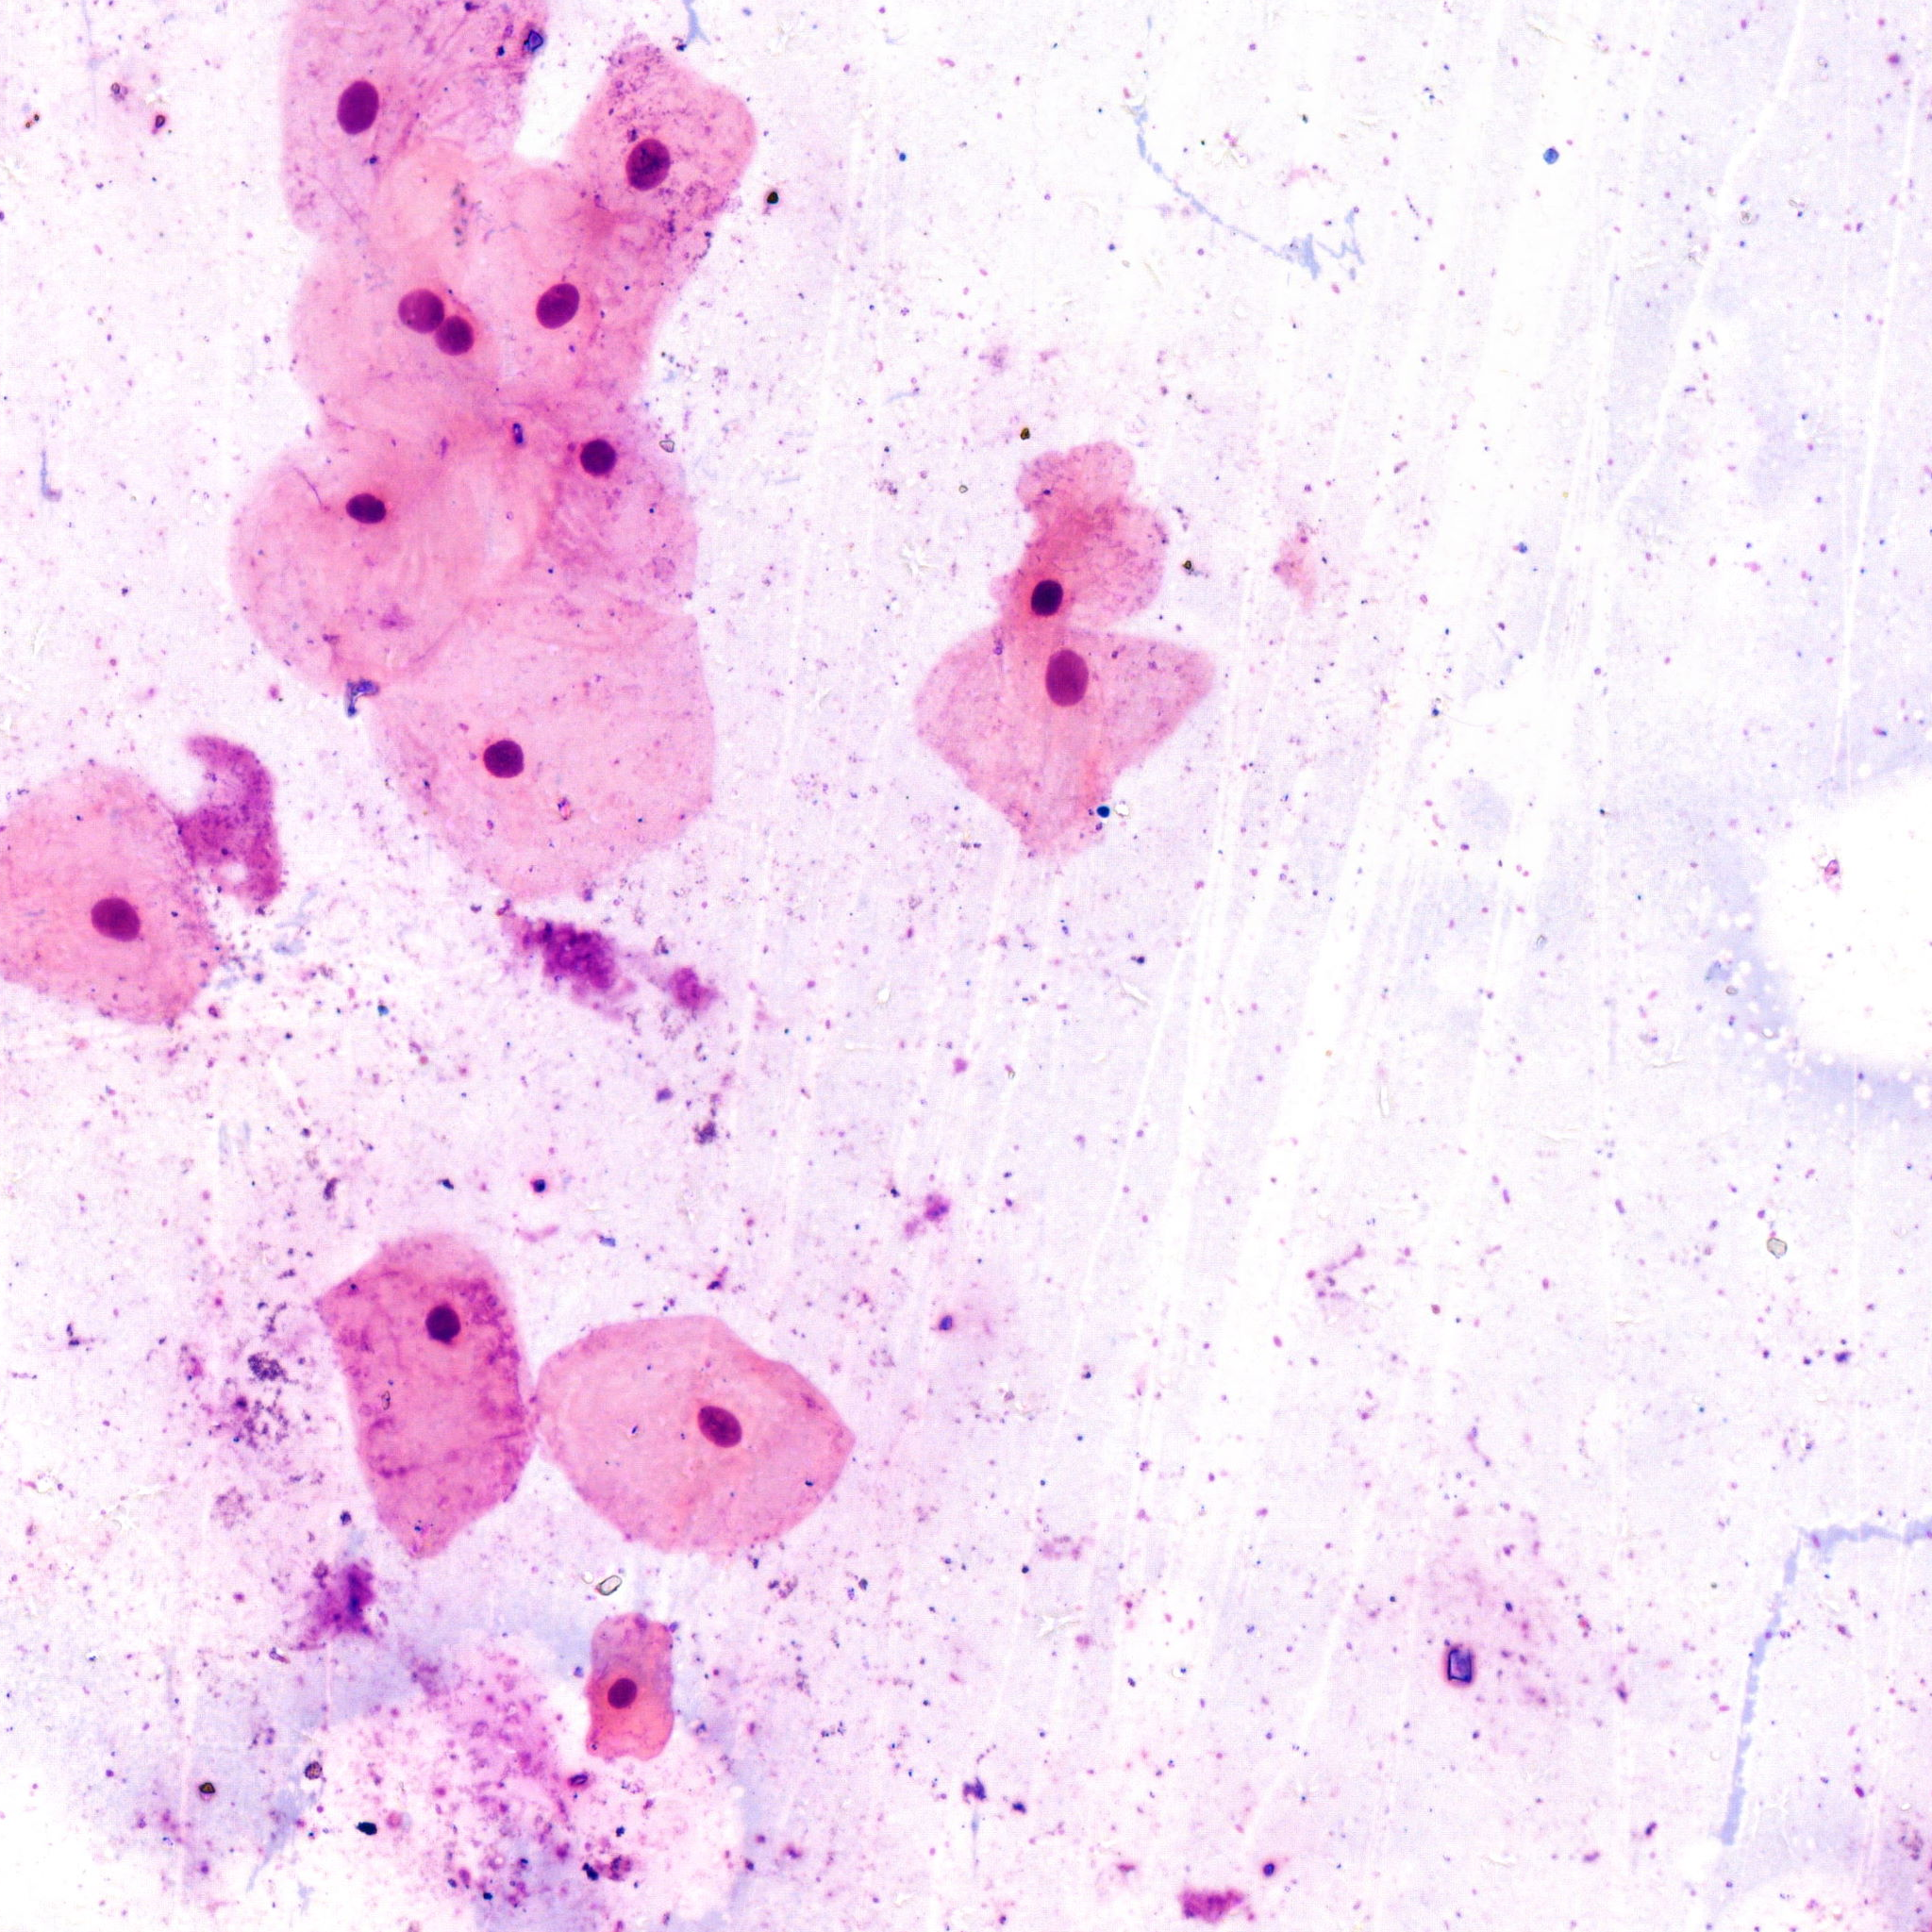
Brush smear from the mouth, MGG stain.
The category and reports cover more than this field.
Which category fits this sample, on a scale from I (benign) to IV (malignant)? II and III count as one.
Category I: benign squamous cells without atypia.
Patient's initial cytology report: Normal.
Review of this slide: Normal.
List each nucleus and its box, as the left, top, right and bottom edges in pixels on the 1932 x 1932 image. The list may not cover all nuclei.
Nuclei: left=337, top=80, right=378, bottom=133; left=625, top=138, right=670, bottom=190; left=536, top=282, right=579, bottom=328; left=398, top=289, right=443, bottom=332; left=435, top=315, right=473, bottom=355; left=578, top=438, right=616, bottom=475; left=344, top=491, right=386, bottom=524; left=1030, top=580, right=1062, bottom=616; left=1044, top=648, right=1089, bottom=706; left=482, top=738, right=524, bottom=777; left=90, top=894, right=141, bottom=941; left=425, top=1303, right=460, bottom=1342; left=697, top=1405, right=741, bottom=1447; left=607, top=1677, right=637, bottom=1708